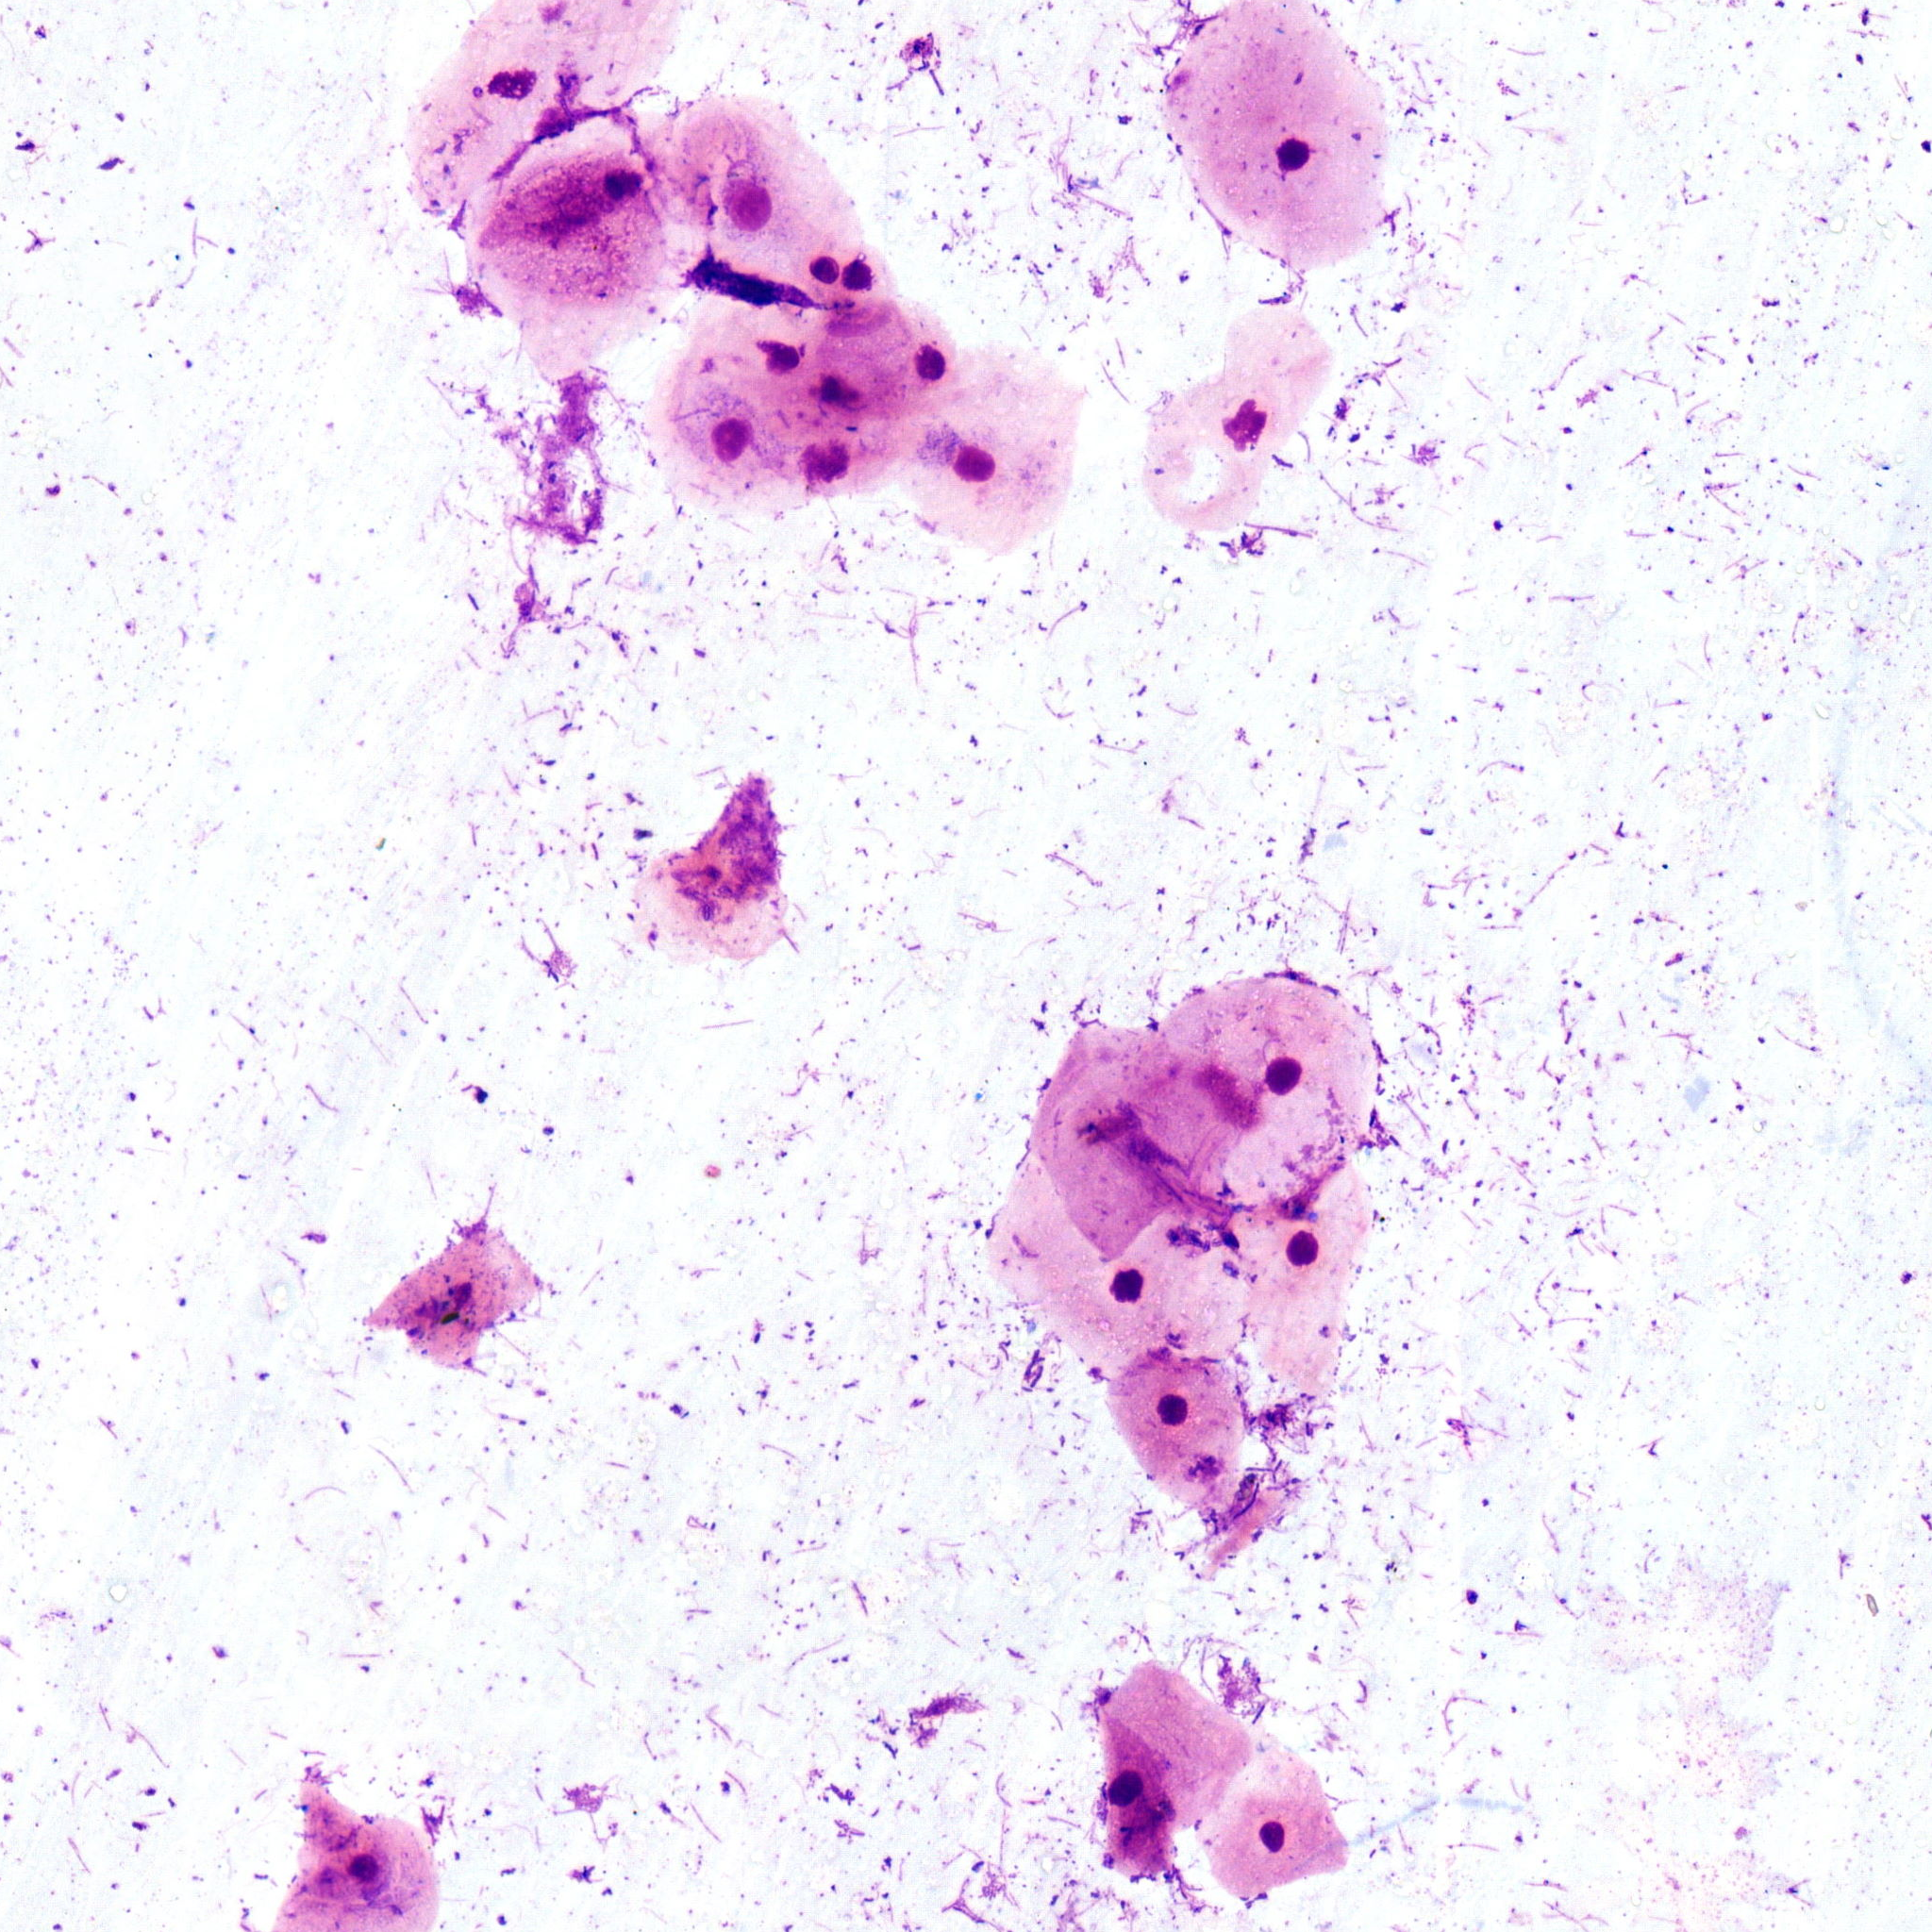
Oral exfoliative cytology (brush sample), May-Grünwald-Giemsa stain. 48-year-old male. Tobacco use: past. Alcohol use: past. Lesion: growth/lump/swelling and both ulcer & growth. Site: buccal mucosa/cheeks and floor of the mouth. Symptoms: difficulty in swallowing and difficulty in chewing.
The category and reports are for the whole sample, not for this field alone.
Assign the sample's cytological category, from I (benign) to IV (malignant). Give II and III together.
Category I: benign squamous cells without atypia.
First report, for the patient: Normal.
Second report, for this slide: Normal, poor quality.
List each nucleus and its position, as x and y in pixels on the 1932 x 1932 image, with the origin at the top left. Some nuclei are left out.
Nuclei: x=513, y=84; x=1292, y=156; x=623, y=185; x=747, y=205; x=825, y=269; x=930, y=362; x=1246, y=422; x=733, y=441; x=974, y=463; x=1283, y=1075; x=1301, y=1248; x=1126, y=1285; x=1172, y=1409; x=1125, y=1787; x=1271, y=1837; x=364, y=1869